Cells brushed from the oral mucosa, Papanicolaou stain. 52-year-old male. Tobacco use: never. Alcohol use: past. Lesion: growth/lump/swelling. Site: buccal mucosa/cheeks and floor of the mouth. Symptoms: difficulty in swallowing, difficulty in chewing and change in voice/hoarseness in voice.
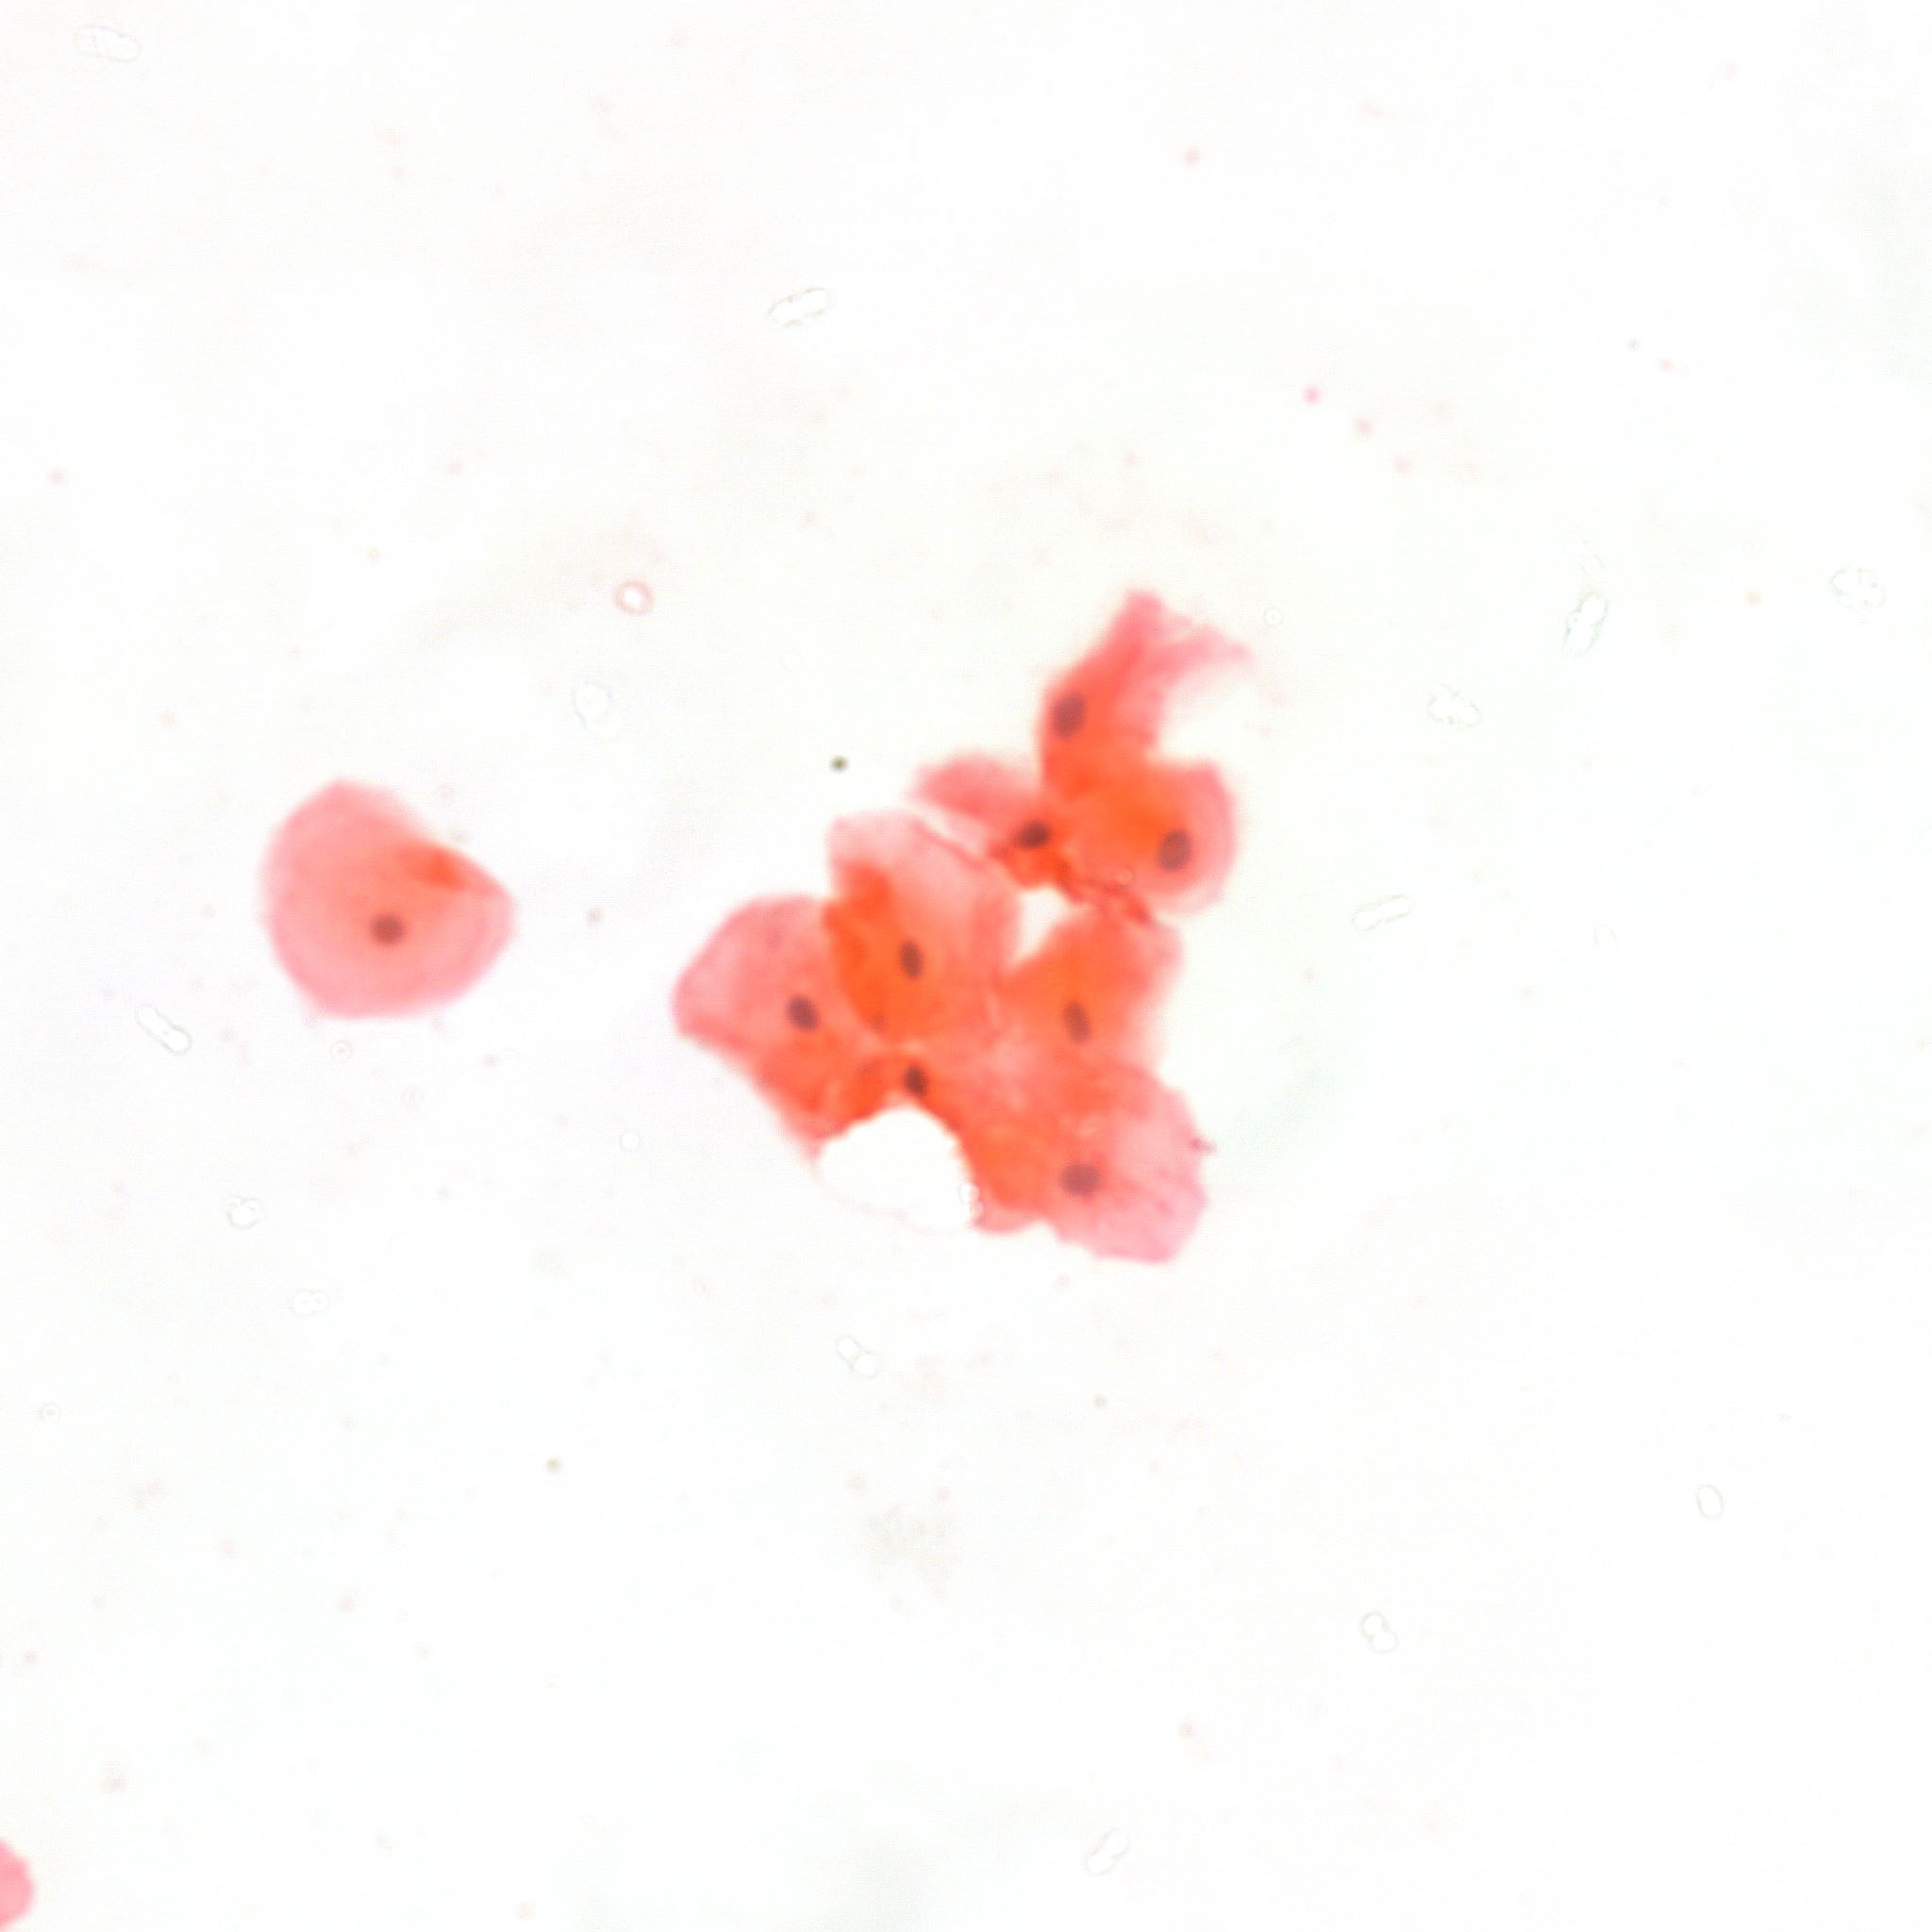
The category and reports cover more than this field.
Cytological category of the sample: I of IV, normal or benign squamous epithelial cells, no cytological atypia.
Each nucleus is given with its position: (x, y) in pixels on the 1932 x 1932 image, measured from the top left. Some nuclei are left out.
Nuclei: (1071, 716); (1034, 834); (1173, 850); (388, 928); (910, 958); (803, 1015); (1078, 1025); (917, 1081); (1082, 1183)
Original report on the patient: Normal.
Later read of this slide: Normal.